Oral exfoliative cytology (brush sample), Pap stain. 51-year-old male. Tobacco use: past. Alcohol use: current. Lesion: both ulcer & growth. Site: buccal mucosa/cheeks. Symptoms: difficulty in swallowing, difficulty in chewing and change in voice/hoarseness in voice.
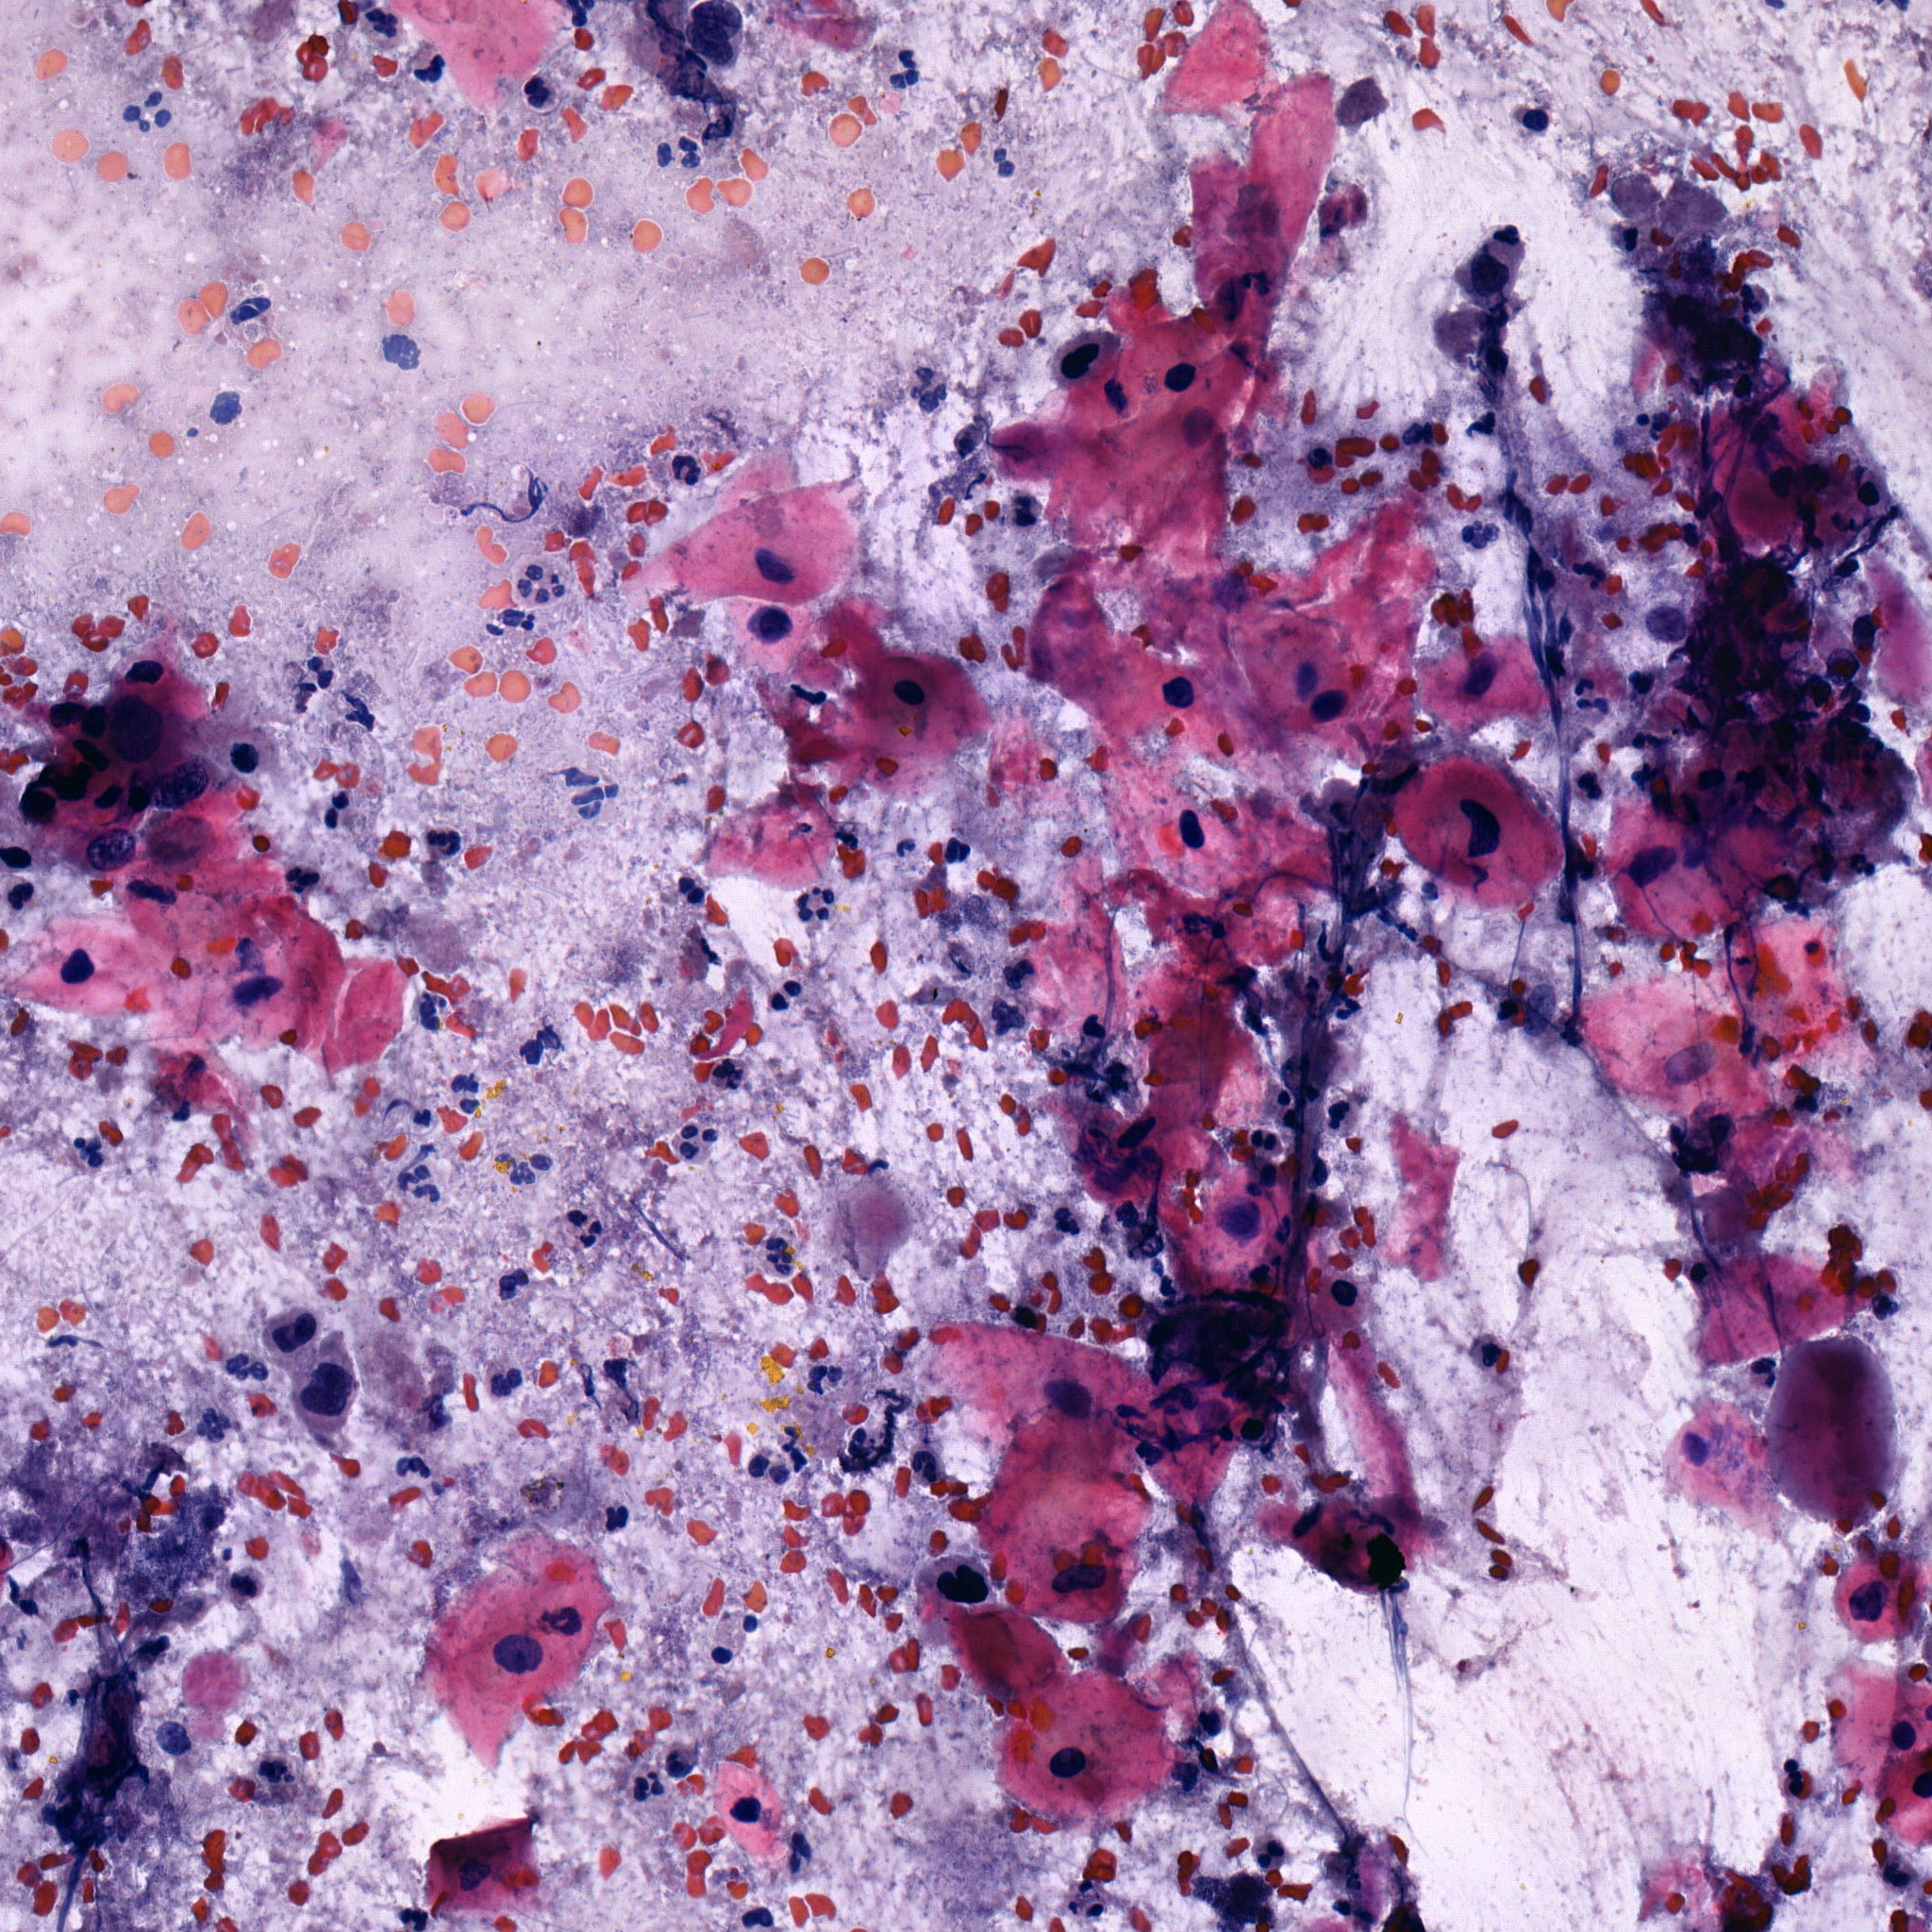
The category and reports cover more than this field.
Sample category IV (scale I to IV): malignant cells with marked atypia.
First report, for the patient: Squamous cell carcinoma.
Second report, for this slide: SCC.
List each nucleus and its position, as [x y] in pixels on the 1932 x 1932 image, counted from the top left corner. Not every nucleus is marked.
Nuclei: [1079 361]; [1180 376]; [1197 425]; [774 566]; [769 625]; [1479 678]; [1307 681]; [909 692]; [1178 692]; [1328 706]; [136 729]; [181 785]; [1191 828]; [1479 829]; [180 842]; [111 850]; [1649 866]; [78 966]; [258 991]; [1690 1065]; [1237 1217]; [326 1389]; [1067 1399]; [1695 1448]; [1078 1578]; [1868 1601]; [518 1654]; [1903 1734]; [1067 1762]; [1922 1784]; [745 1809]; [474 1874]